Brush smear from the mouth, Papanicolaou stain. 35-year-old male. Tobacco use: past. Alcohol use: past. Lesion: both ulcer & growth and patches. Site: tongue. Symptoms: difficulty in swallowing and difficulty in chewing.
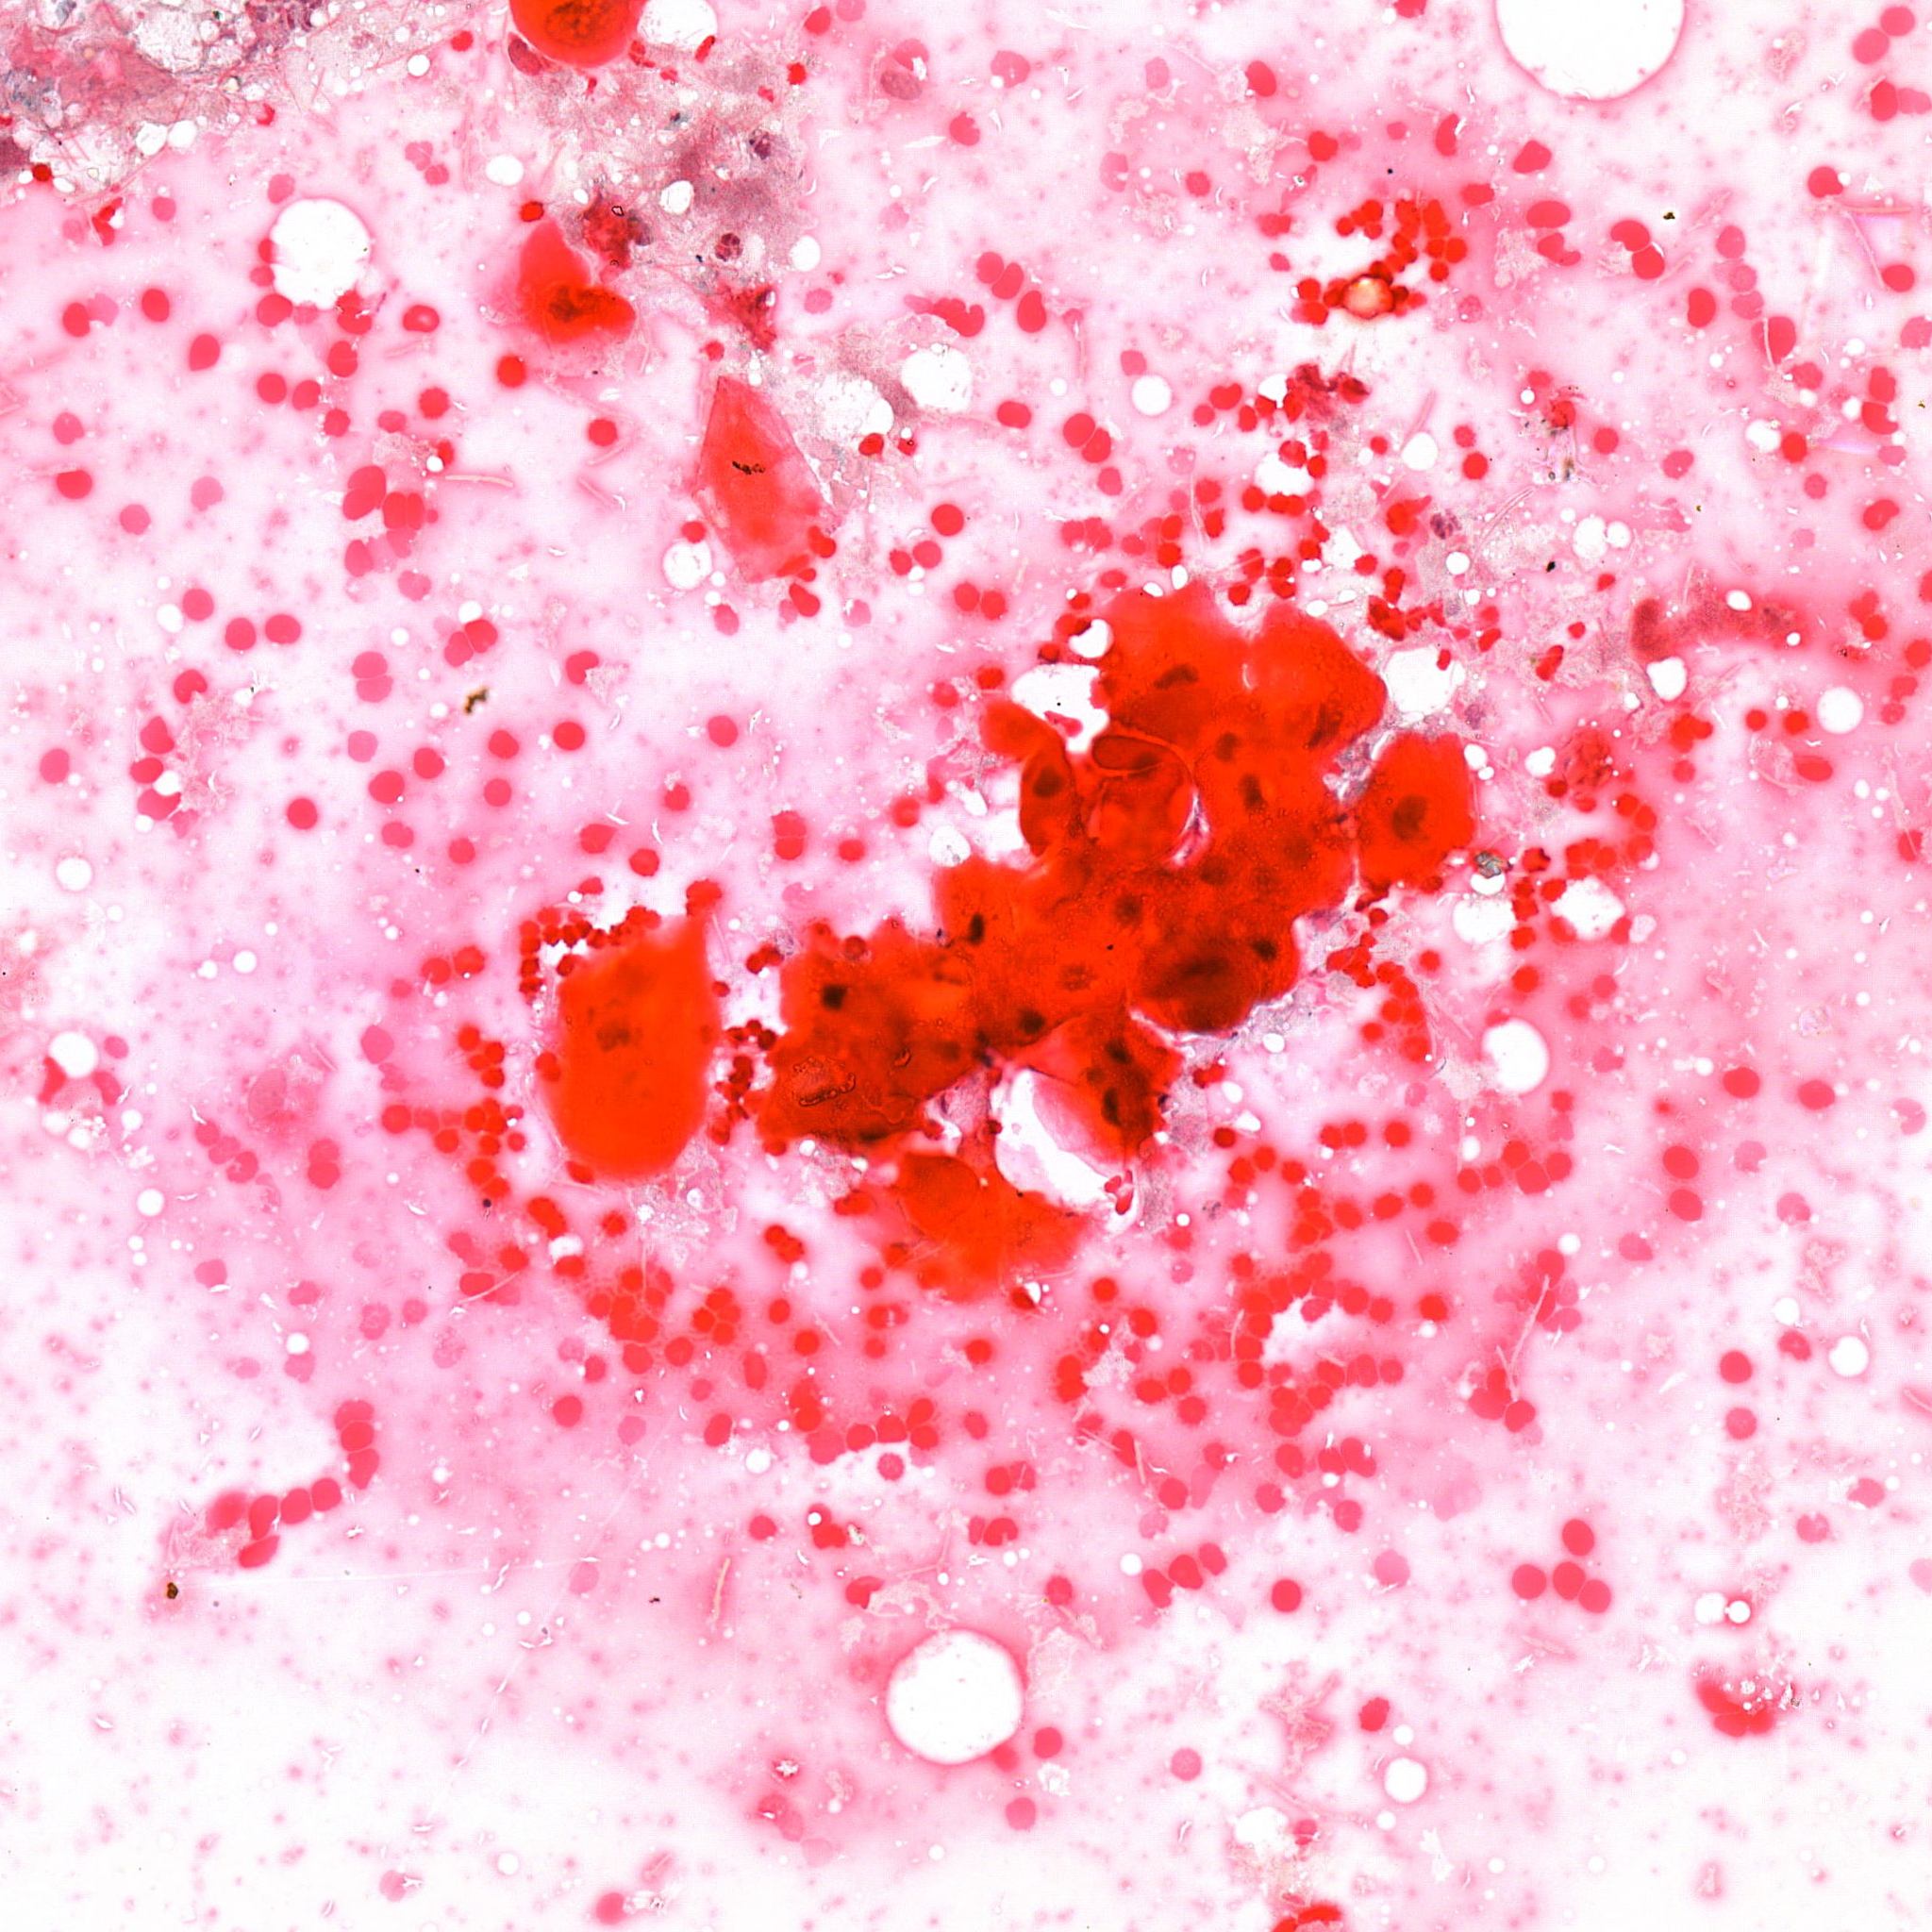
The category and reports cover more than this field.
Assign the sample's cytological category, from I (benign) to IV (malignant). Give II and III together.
Category IV: malignant cells with marked atypia.
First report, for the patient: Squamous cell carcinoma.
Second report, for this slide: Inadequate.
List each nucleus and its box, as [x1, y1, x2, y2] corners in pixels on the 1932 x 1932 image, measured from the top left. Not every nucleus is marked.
Nuclei: [544, 3, 598, 49]; [1030, 766, 1070, 798]; [1392, 795, 1427, 841]; [1114, 896, 1141, 926]; [820, 984, 848, 1010]; [1023, 1008, 1044, 1033]; [598, 1022, 627, 1051]